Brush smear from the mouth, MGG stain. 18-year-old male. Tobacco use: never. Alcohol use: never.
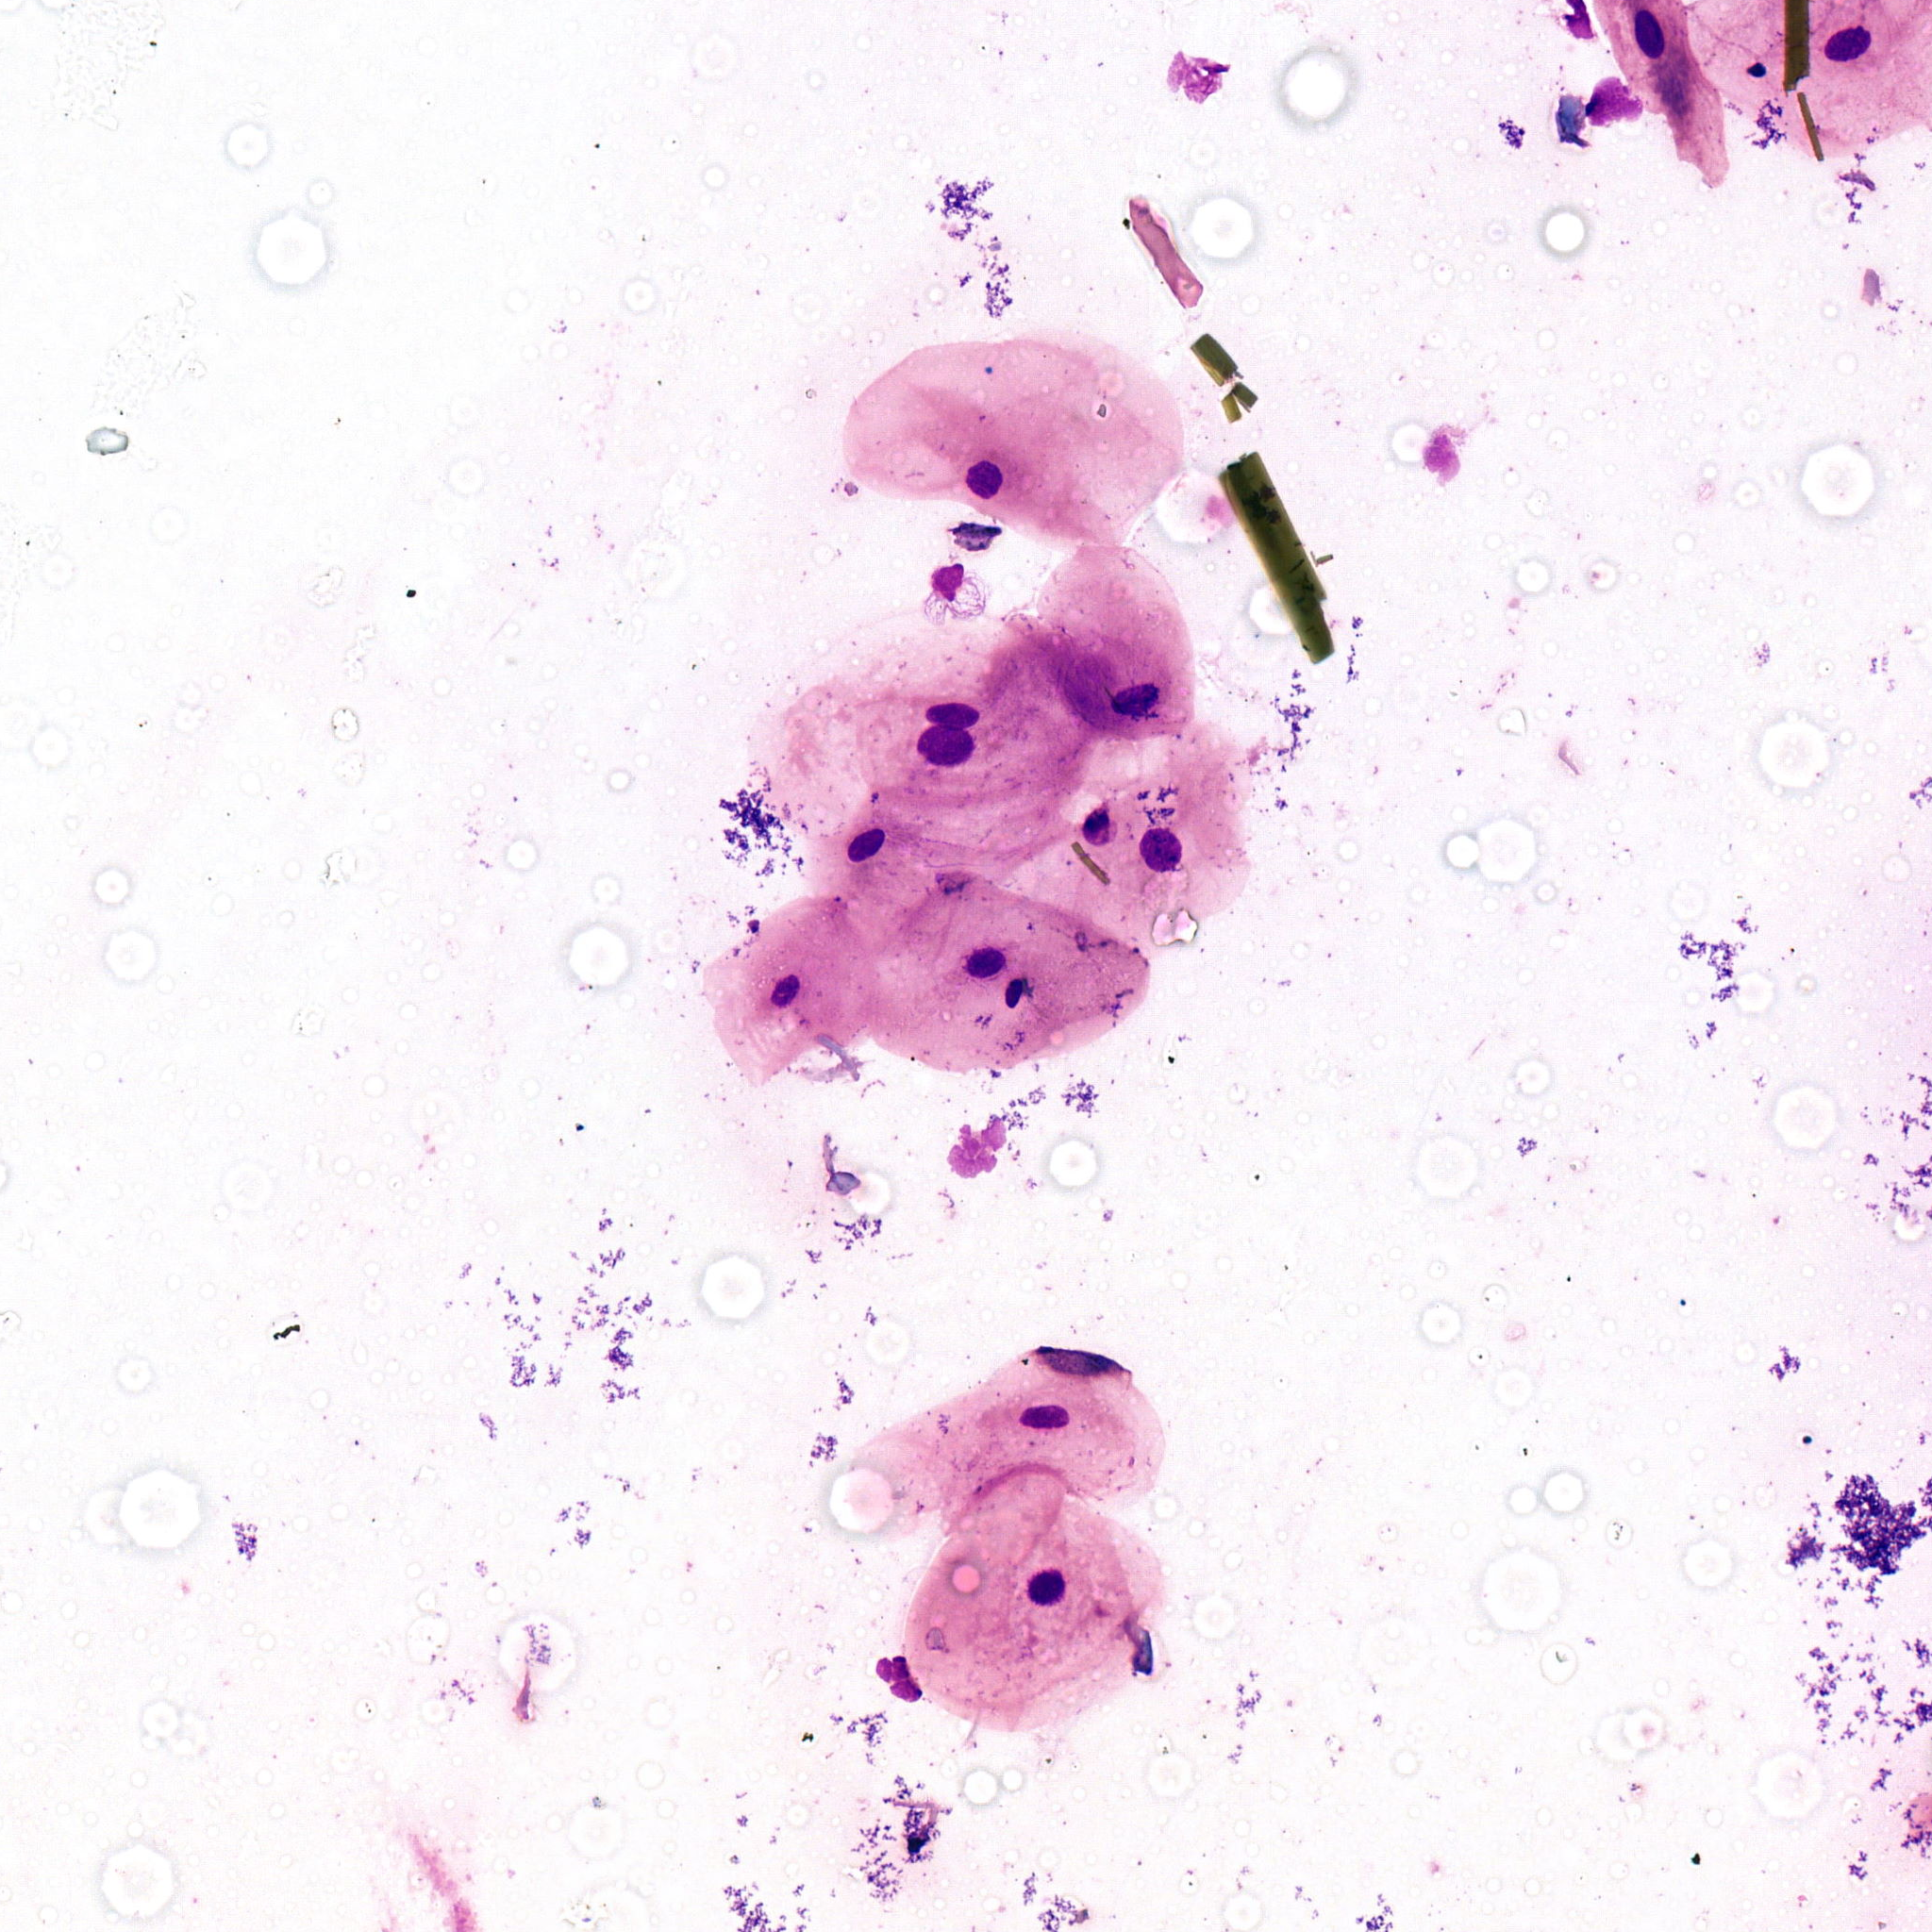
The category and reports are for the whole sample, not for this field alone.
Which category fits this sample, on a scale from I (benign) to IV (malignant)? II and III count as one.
Category I: benign squamous cells without atypia.
Original report on the patient: Normal.
Later read of this slide: NILM.
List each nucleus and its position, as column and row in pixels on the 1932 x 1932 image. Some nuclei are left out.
Nuclei: column 1649, row 33; column 1848, row 43; column 983, row 479; column 1134, row 700; column 952, row 716; column 945, row 746; column 1099, row 825; column 866, row 845; column 1160, row 850; column 984, row 962; column 785, row 990; column 1043, row 1416; column 1046, row 1587